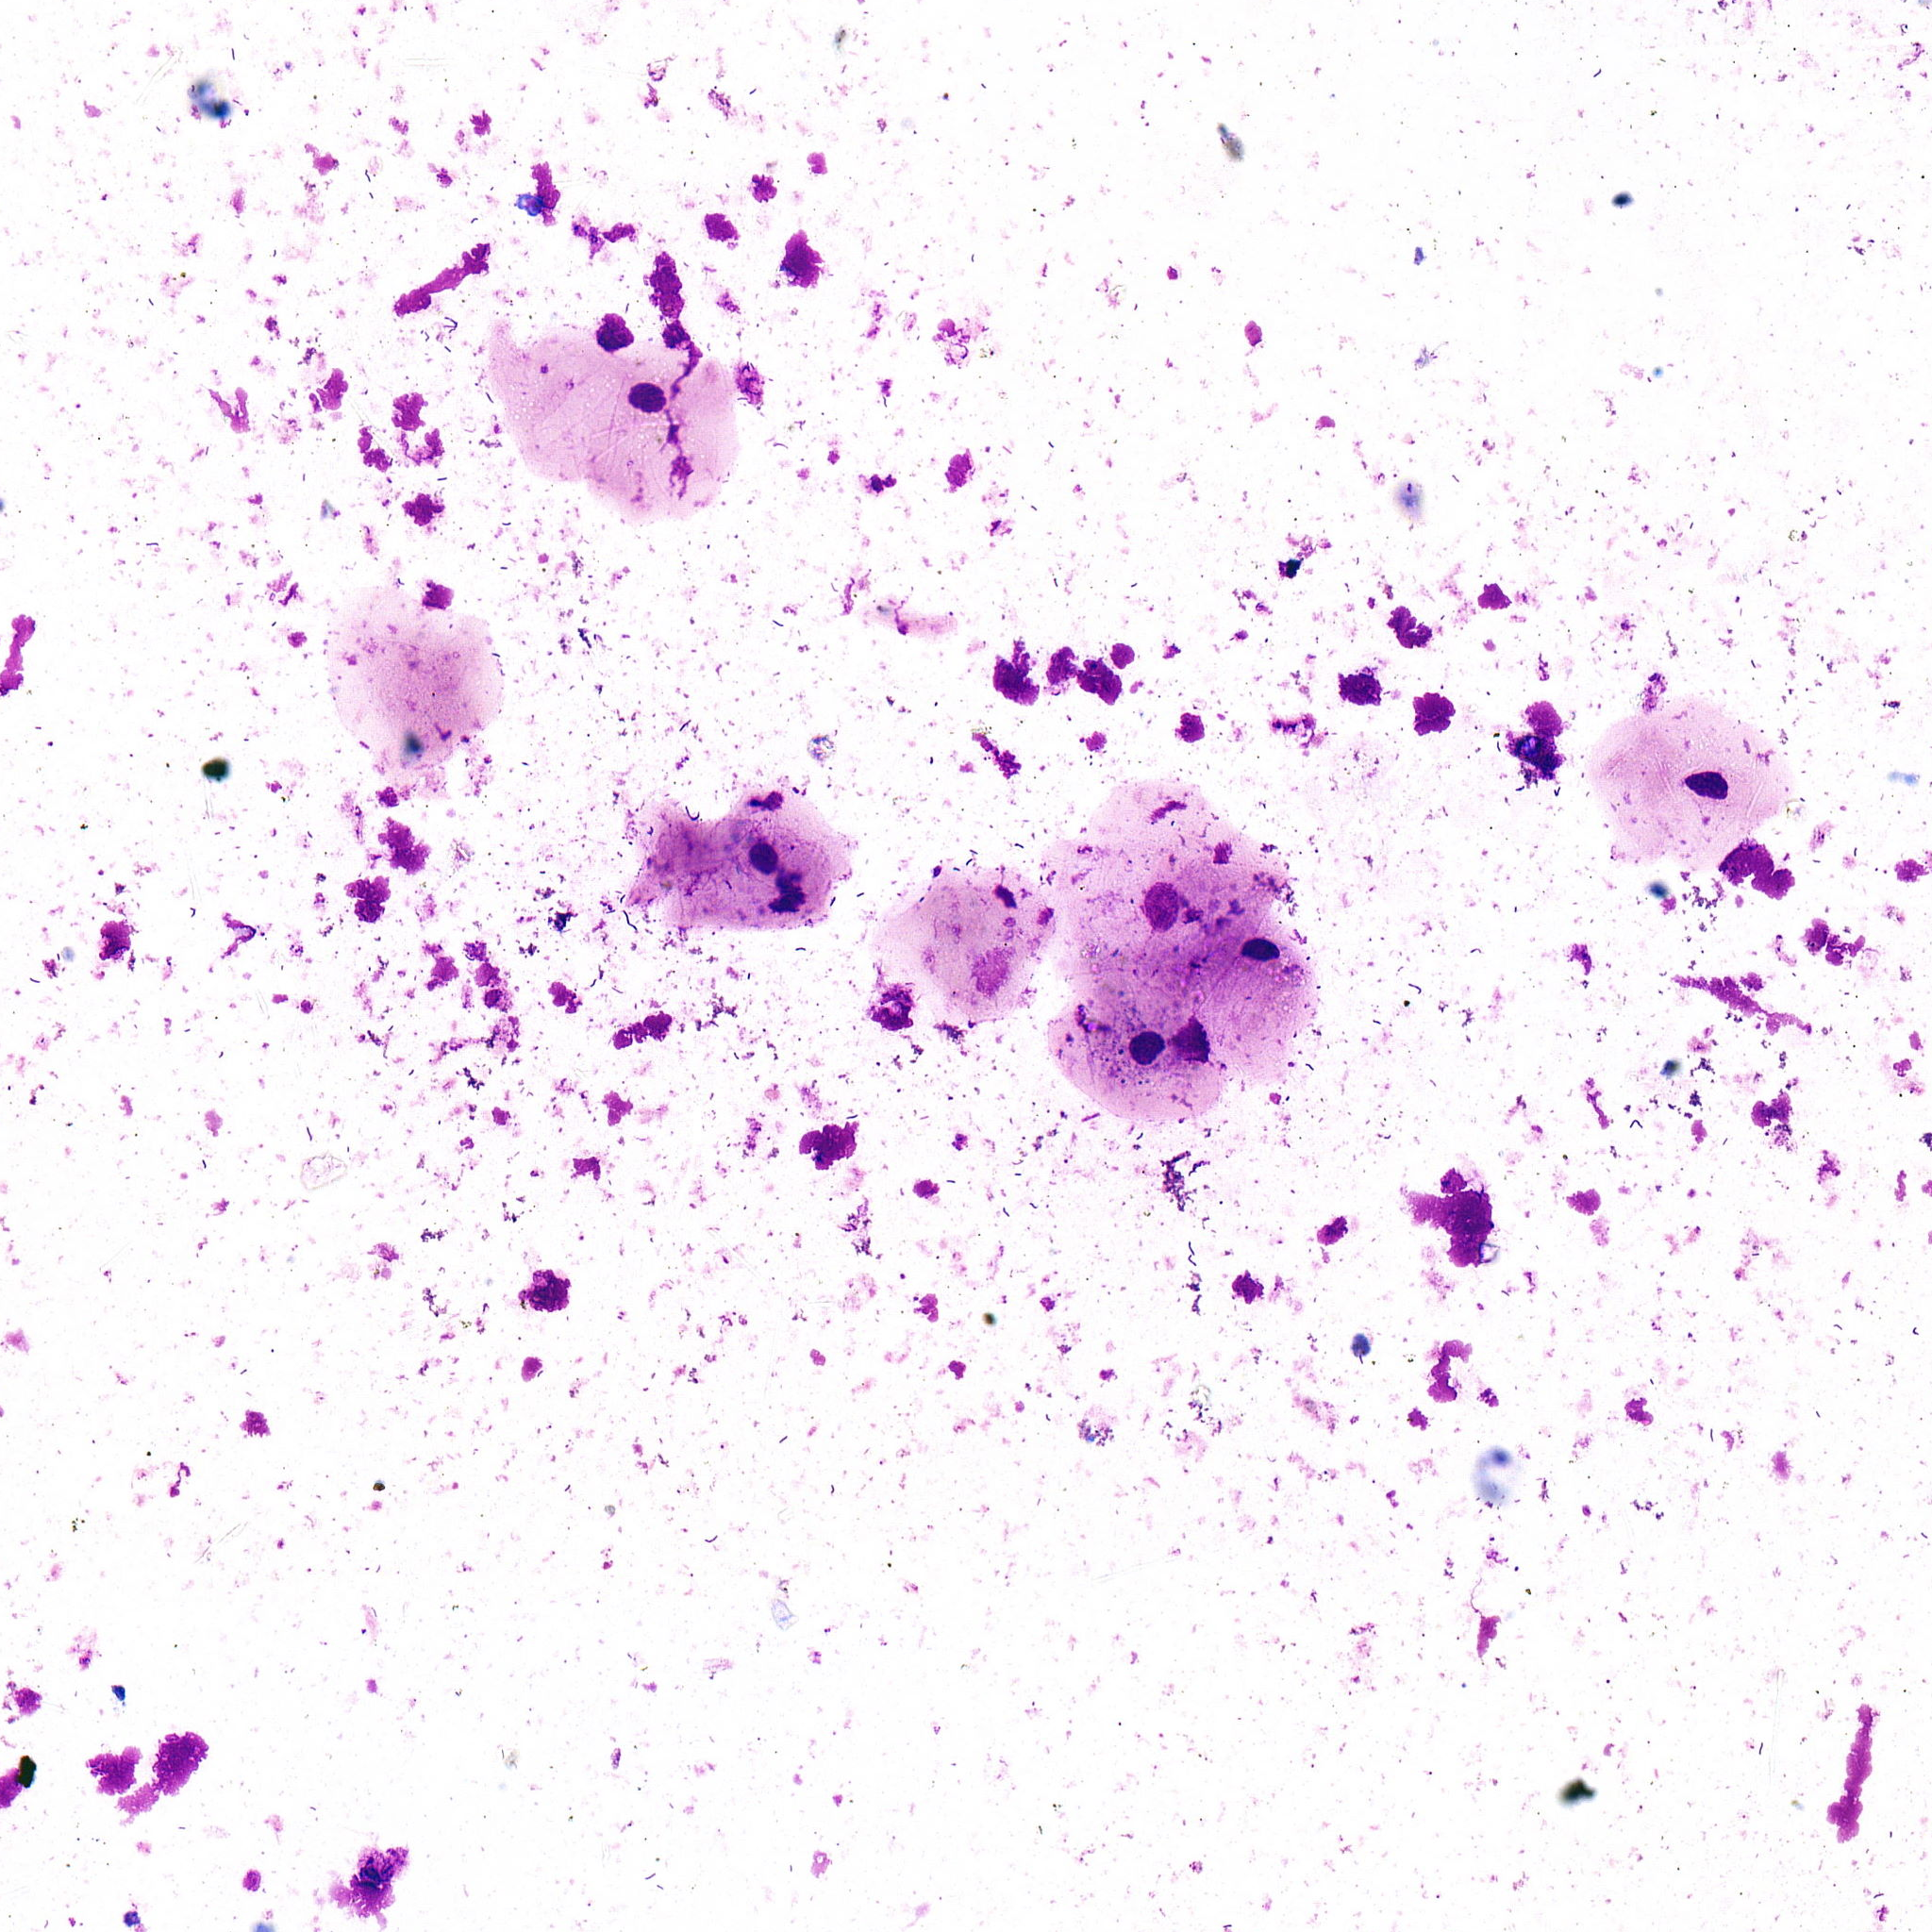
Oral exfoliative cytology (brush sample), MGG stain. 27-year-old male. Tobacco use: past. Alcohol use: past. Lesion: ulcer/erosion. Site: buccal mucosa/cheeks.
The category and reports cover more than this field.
Cytological category of the sample: I of IV, benign squamous cells without atypia.
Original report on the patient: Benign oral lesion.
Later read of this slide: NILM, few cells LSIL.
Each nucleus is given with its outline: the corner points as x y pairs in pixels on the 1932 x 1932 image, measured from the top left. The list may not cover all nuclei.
- [628 391 629 403 645 413 657 413 666 404 665 392 654 383 638 382]: nucleus
- [1684 781 1685 785 1691 791 1704 797 1724 800 1729 794 1727 782 1718 771 1698 771 1690 774]: nucleus
- [749 849 749 859 752 864 763 875 770 875 777 865 777 855 774 849 763 841 755 843]: nucleus
- [1144 898 1145 919 1153 930 1165 931 1177 922 1179 917 1179 902 1172 884 1167 883 1167 880 1160 880 1152 884]: nucleus
- [1240 949 1240 954 1242 957 1252 958 1260 962 1270 961 1281 955 1280 950 1272 941 1262 937 1256 937 1246 941]: nucleus
- [1129 1044 1130 1056 1140 1065 1152 1063 1156 1057 1165 1048 1164 1040 1154 1029 1142 1031]: nucleus